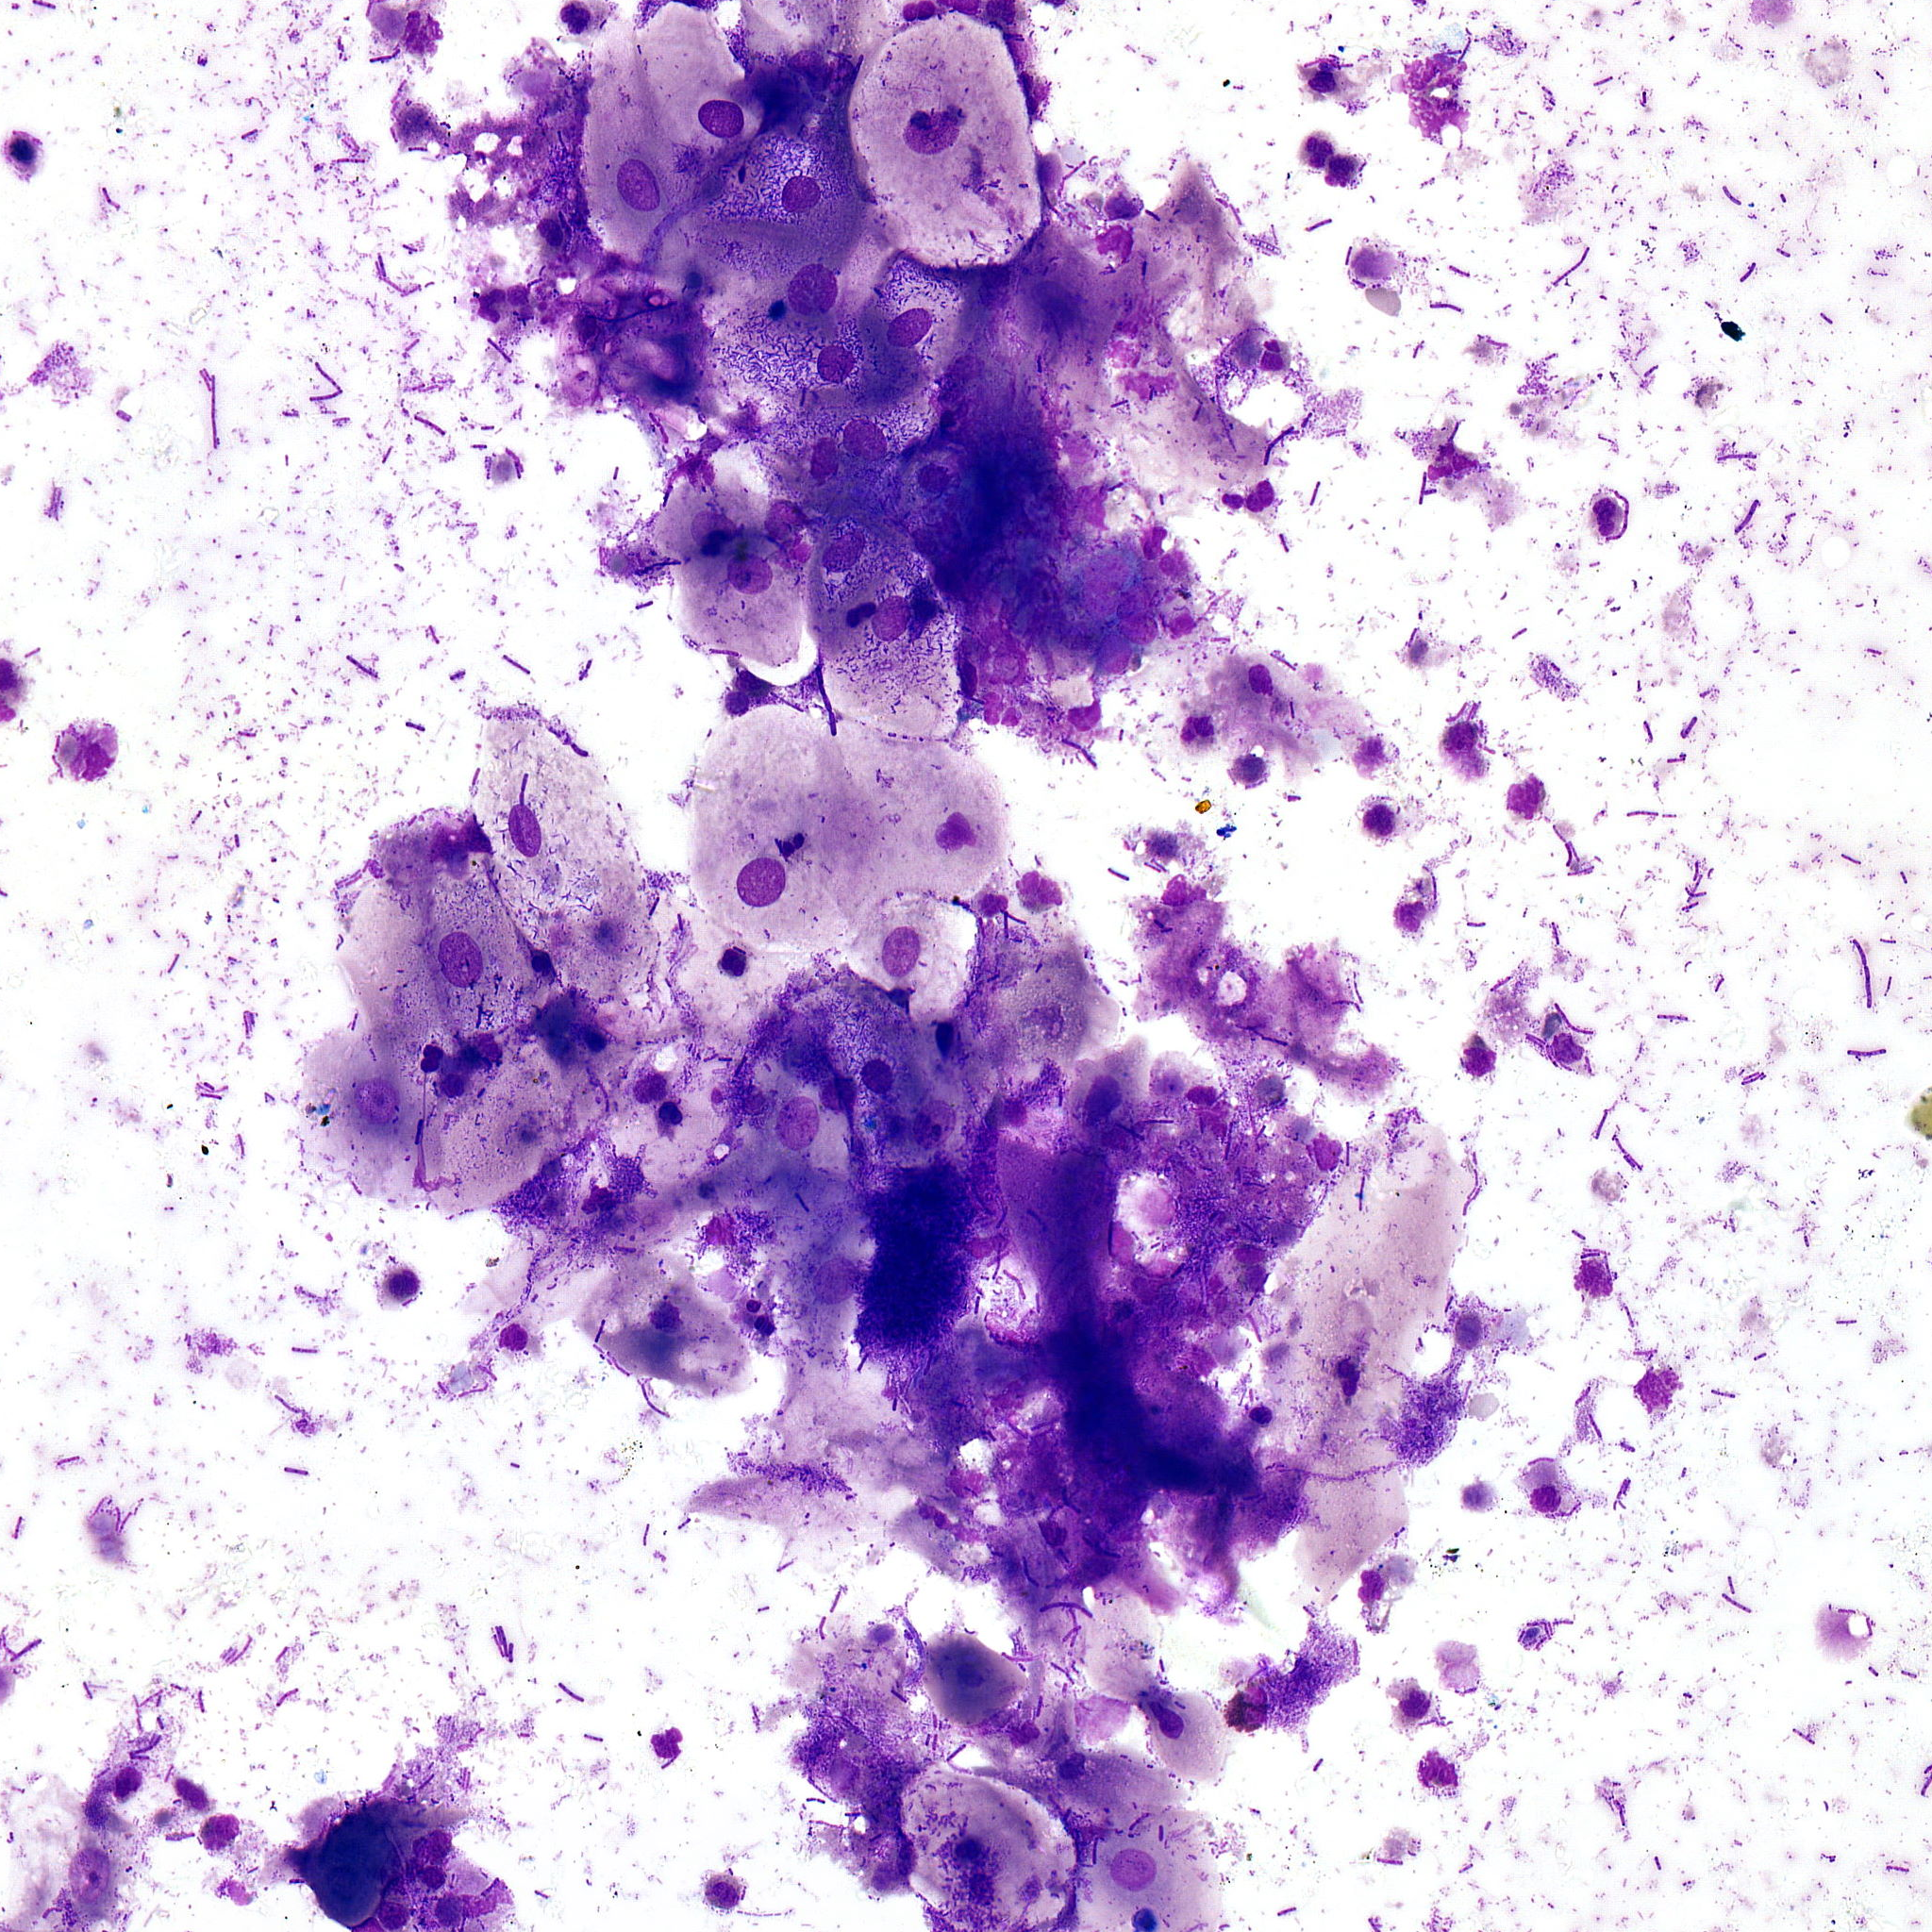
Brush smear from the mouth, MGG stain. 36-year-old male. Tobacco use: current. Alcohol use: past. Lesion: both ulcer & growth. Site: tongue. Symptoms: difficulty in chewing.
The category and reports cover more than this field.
Cytological category of the sample: II or III of IV, changes from mild to suspicious, short of a definite malignant diagnosis.
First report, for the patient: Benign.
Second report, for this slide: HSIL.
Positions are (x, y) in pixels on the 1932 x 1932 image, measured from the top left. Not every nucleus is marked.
Nuclei: (721, 119); (933, 130); (638, 184); (801, 195); (812, 290); (910, 328); (836, 364); (864, 440); (824, 459); (933, 478); (843, 550); (749, 575); (891, 618); (525, 828); (954, 832); (761, 882); (901, 950); (460, 960); (876, 1077); (797, 1124); (838, 1280); (666, 1315); (971, 1676); (1171, 1724); (1132, 1869)